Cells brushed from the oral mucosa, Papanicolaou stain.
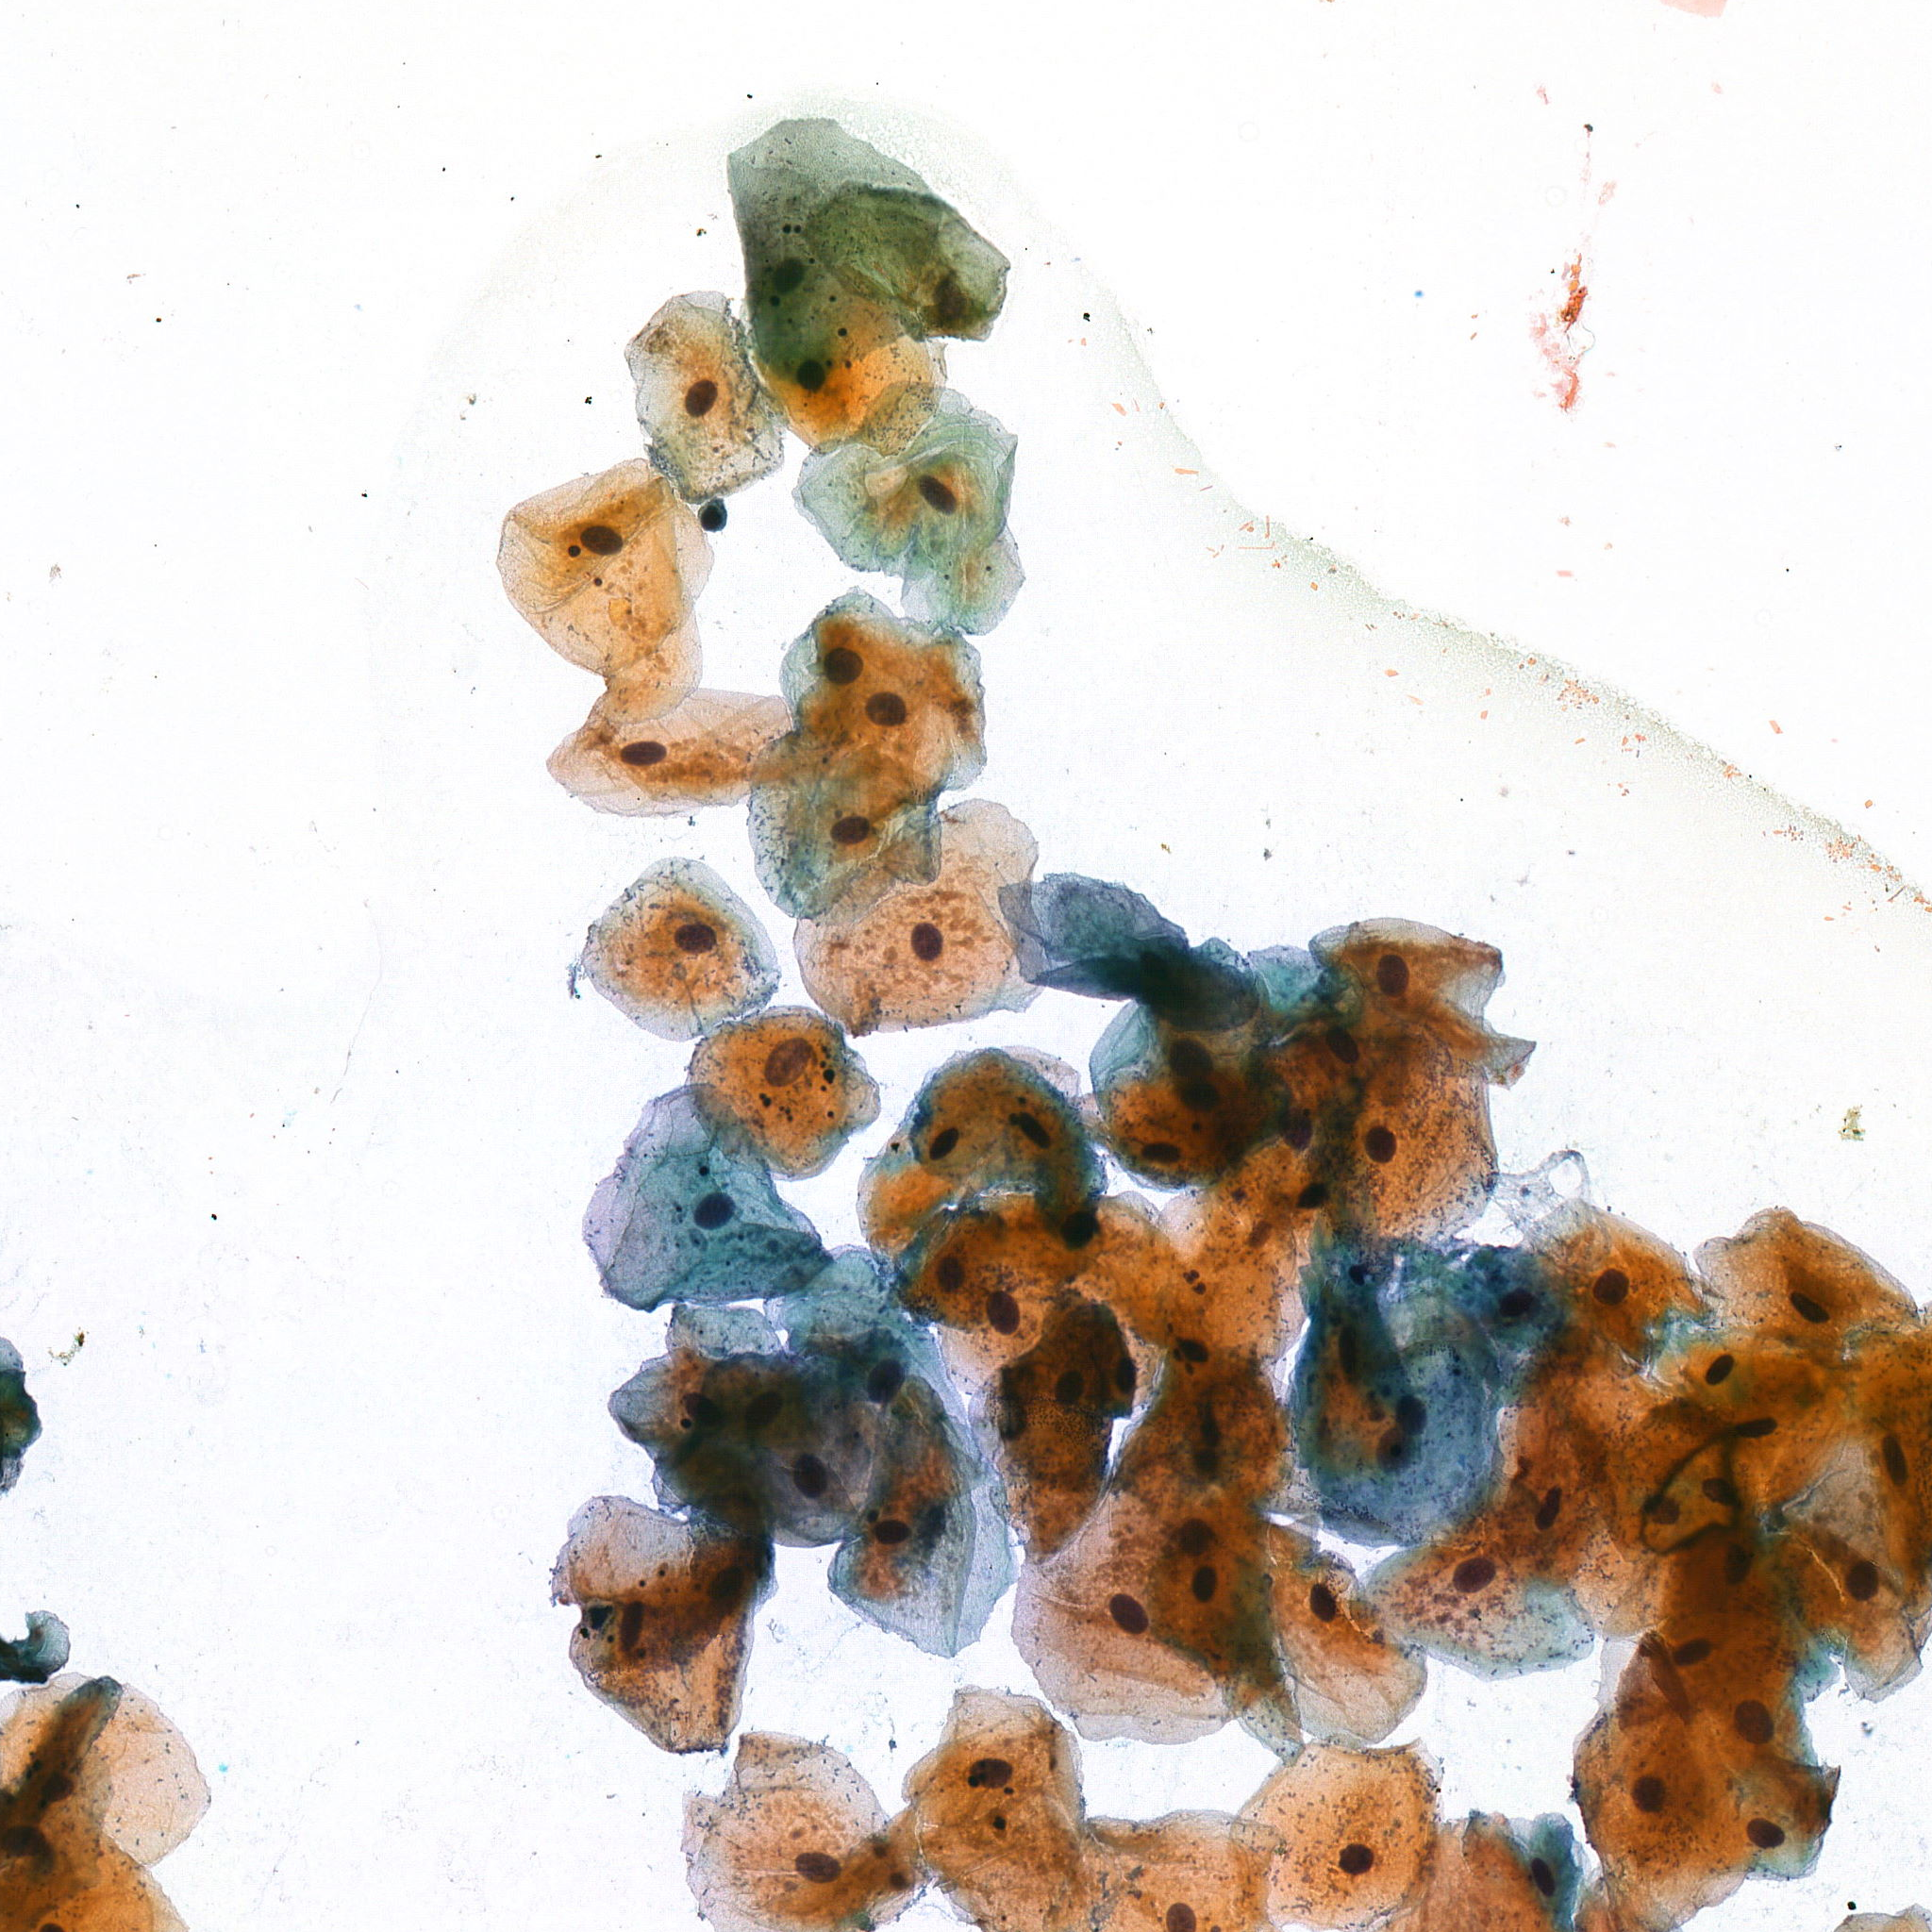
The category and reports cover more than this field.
Cytological category of the sample: I of IV, benign squamous cells without atypia.
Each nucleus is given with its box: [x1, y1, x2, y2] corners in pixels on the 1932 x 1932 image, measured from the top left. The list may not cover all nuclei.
Nuclei: [774, 258, 804, 293]; [798, 361, 825, 392]; [686, 379, 719, 418]; [916, 474, 957, 515]; [579, 526, 624, 557]; [824, 648, 863, 684]; [867, 691, 906, 725]; [620, 741, 668, 766]; [830, 817, 869, 844]; [675, 924, 718, 957]; [910, 922, 944, 960]; [1378, 954, 1409, 998]; [1327, 1028, 1358, 1063]; [1168, 1040, 1211, 1084]; [764, 1037, 810, 1088]; [1279, 1107, 1311, 1154]; [1008, 1113, 1050, 1149]; [929, 1126, 958, 1159]; [1364, 1125, 1396, 1163]; [1140, 1143, 1180, 1166]; [1297, 1182, 1329, 1209]; [695, 1192, 735, 1229]; [936, 1255, 965, 1293]; [1594, 1270, 1629, 1306]; [1501, 1288, 1531, 1316]; [1790, 1292, 1829, 1324]; [985, 1291, 1019, 1336]; [1177, 1338, 1209, 1363]; [1337, 1325, 1358, 1382]; [1706, 1354, 1734, 1385]; [865, 1357, 905, 1402]; [1056, 1371, 1083, 1405]; [681, 1392, 722, 1426]; [745, 1392, 779, 1428]; [1395, 1397, 1428, 1437]; [1200, 1402, 1222, 1447]; [1733, 1417, 1776, 1438]; [1373, 1426, 1416, 1474]; [1882, 1436, 1908, 1486]; [791, 1454, 825, 1499]; [1704, 1478, 1745, 1511]; [1537, 1486, 1561, 1530]; [1643, 1494, 1681, 1525]; [874, 1521, 912, 1544]; [1179, 1517, 1212, 1558]; [1724, 1543, 1750, 1587]; [1453, 1557, 1497, 1593]; [1847, 1559, 1878, 1601]; [708, 1564, 742, 1600]; [1191, 1566, 1215, 1603]; [1309, 1583, 1336, 1623]; [1108, 1592, 1147, 1637]; [622, 1600, 643, 1651]; [1674, 1637, 1713, 1665]; [1734, 1700, 1775, 1743]; [970, 1759, 1012, 1790]; [1629, 1777, 1664, 1811]; [1746, 1819, 1785, 1848]; [1339, 1843, 1374, 1875]; [795, 1852, 841, 1886]; [1531, 1857, 1556, 1897]; [1165, 1902, 1197, 1932]
Original report on the patient: Absence of atypical or abnormal cells.
Later read of this slide: NILM.